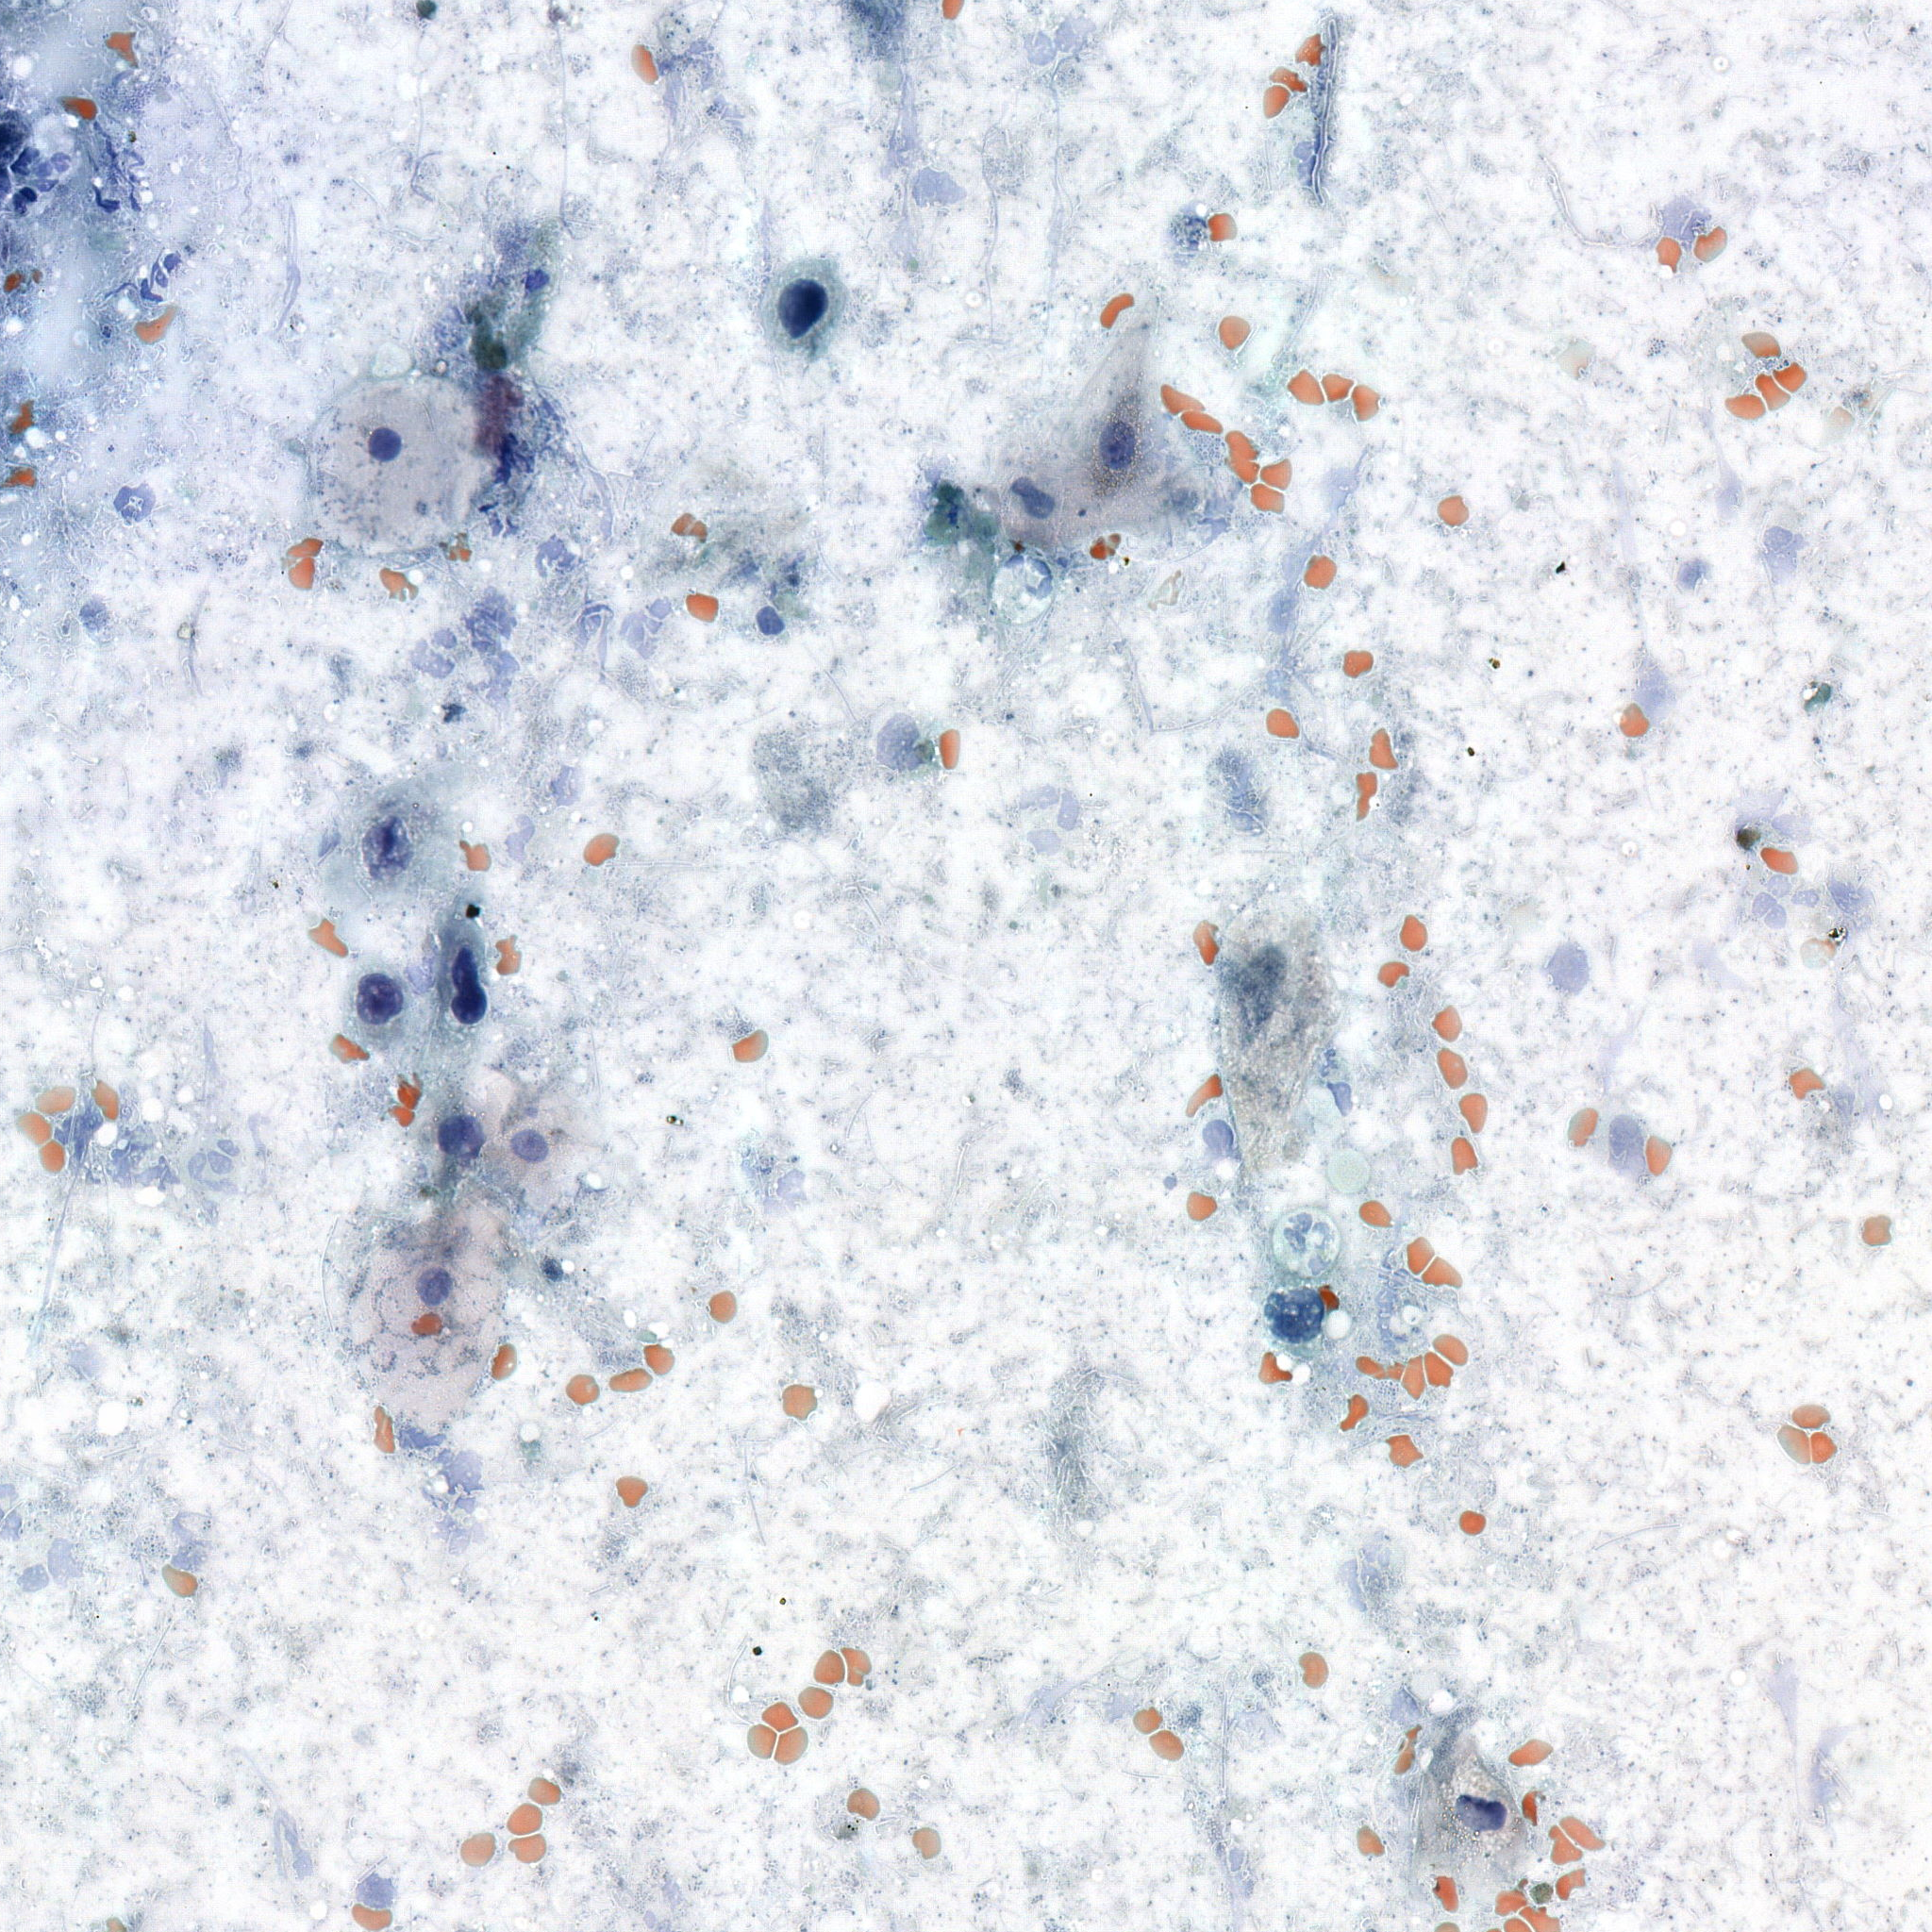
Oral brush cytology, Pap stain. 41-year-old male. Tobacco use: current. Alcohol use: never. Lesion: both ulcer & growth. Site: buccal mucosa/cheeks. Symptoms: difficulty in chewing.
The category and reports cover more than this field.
Cytological category of the sample: II or III of IV, mild changes up to atypical or suspicious cells, not definitely malignant.
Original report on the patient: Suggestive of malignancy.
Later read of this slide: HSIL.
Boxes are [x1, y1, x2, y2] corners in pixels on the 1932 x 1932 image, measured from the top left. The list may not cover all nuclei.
Nuclei: [775, 277, 830, 341]; [367, 427, 402, 462]; [1101, 422, 1135, 468]; [1024, 491, 1052, 519]; [362, 816, 413, 877]; [1234, 947, 1281, 1025]; [358, 974, 400, 1025]; [439, 1116, 486, 1161]; [511, 1131, 547, 1160]; [417, 1269, 451, 1305]; [1263, 1291, 1324, 1342]; [1457, 1796, 1508, 1830]